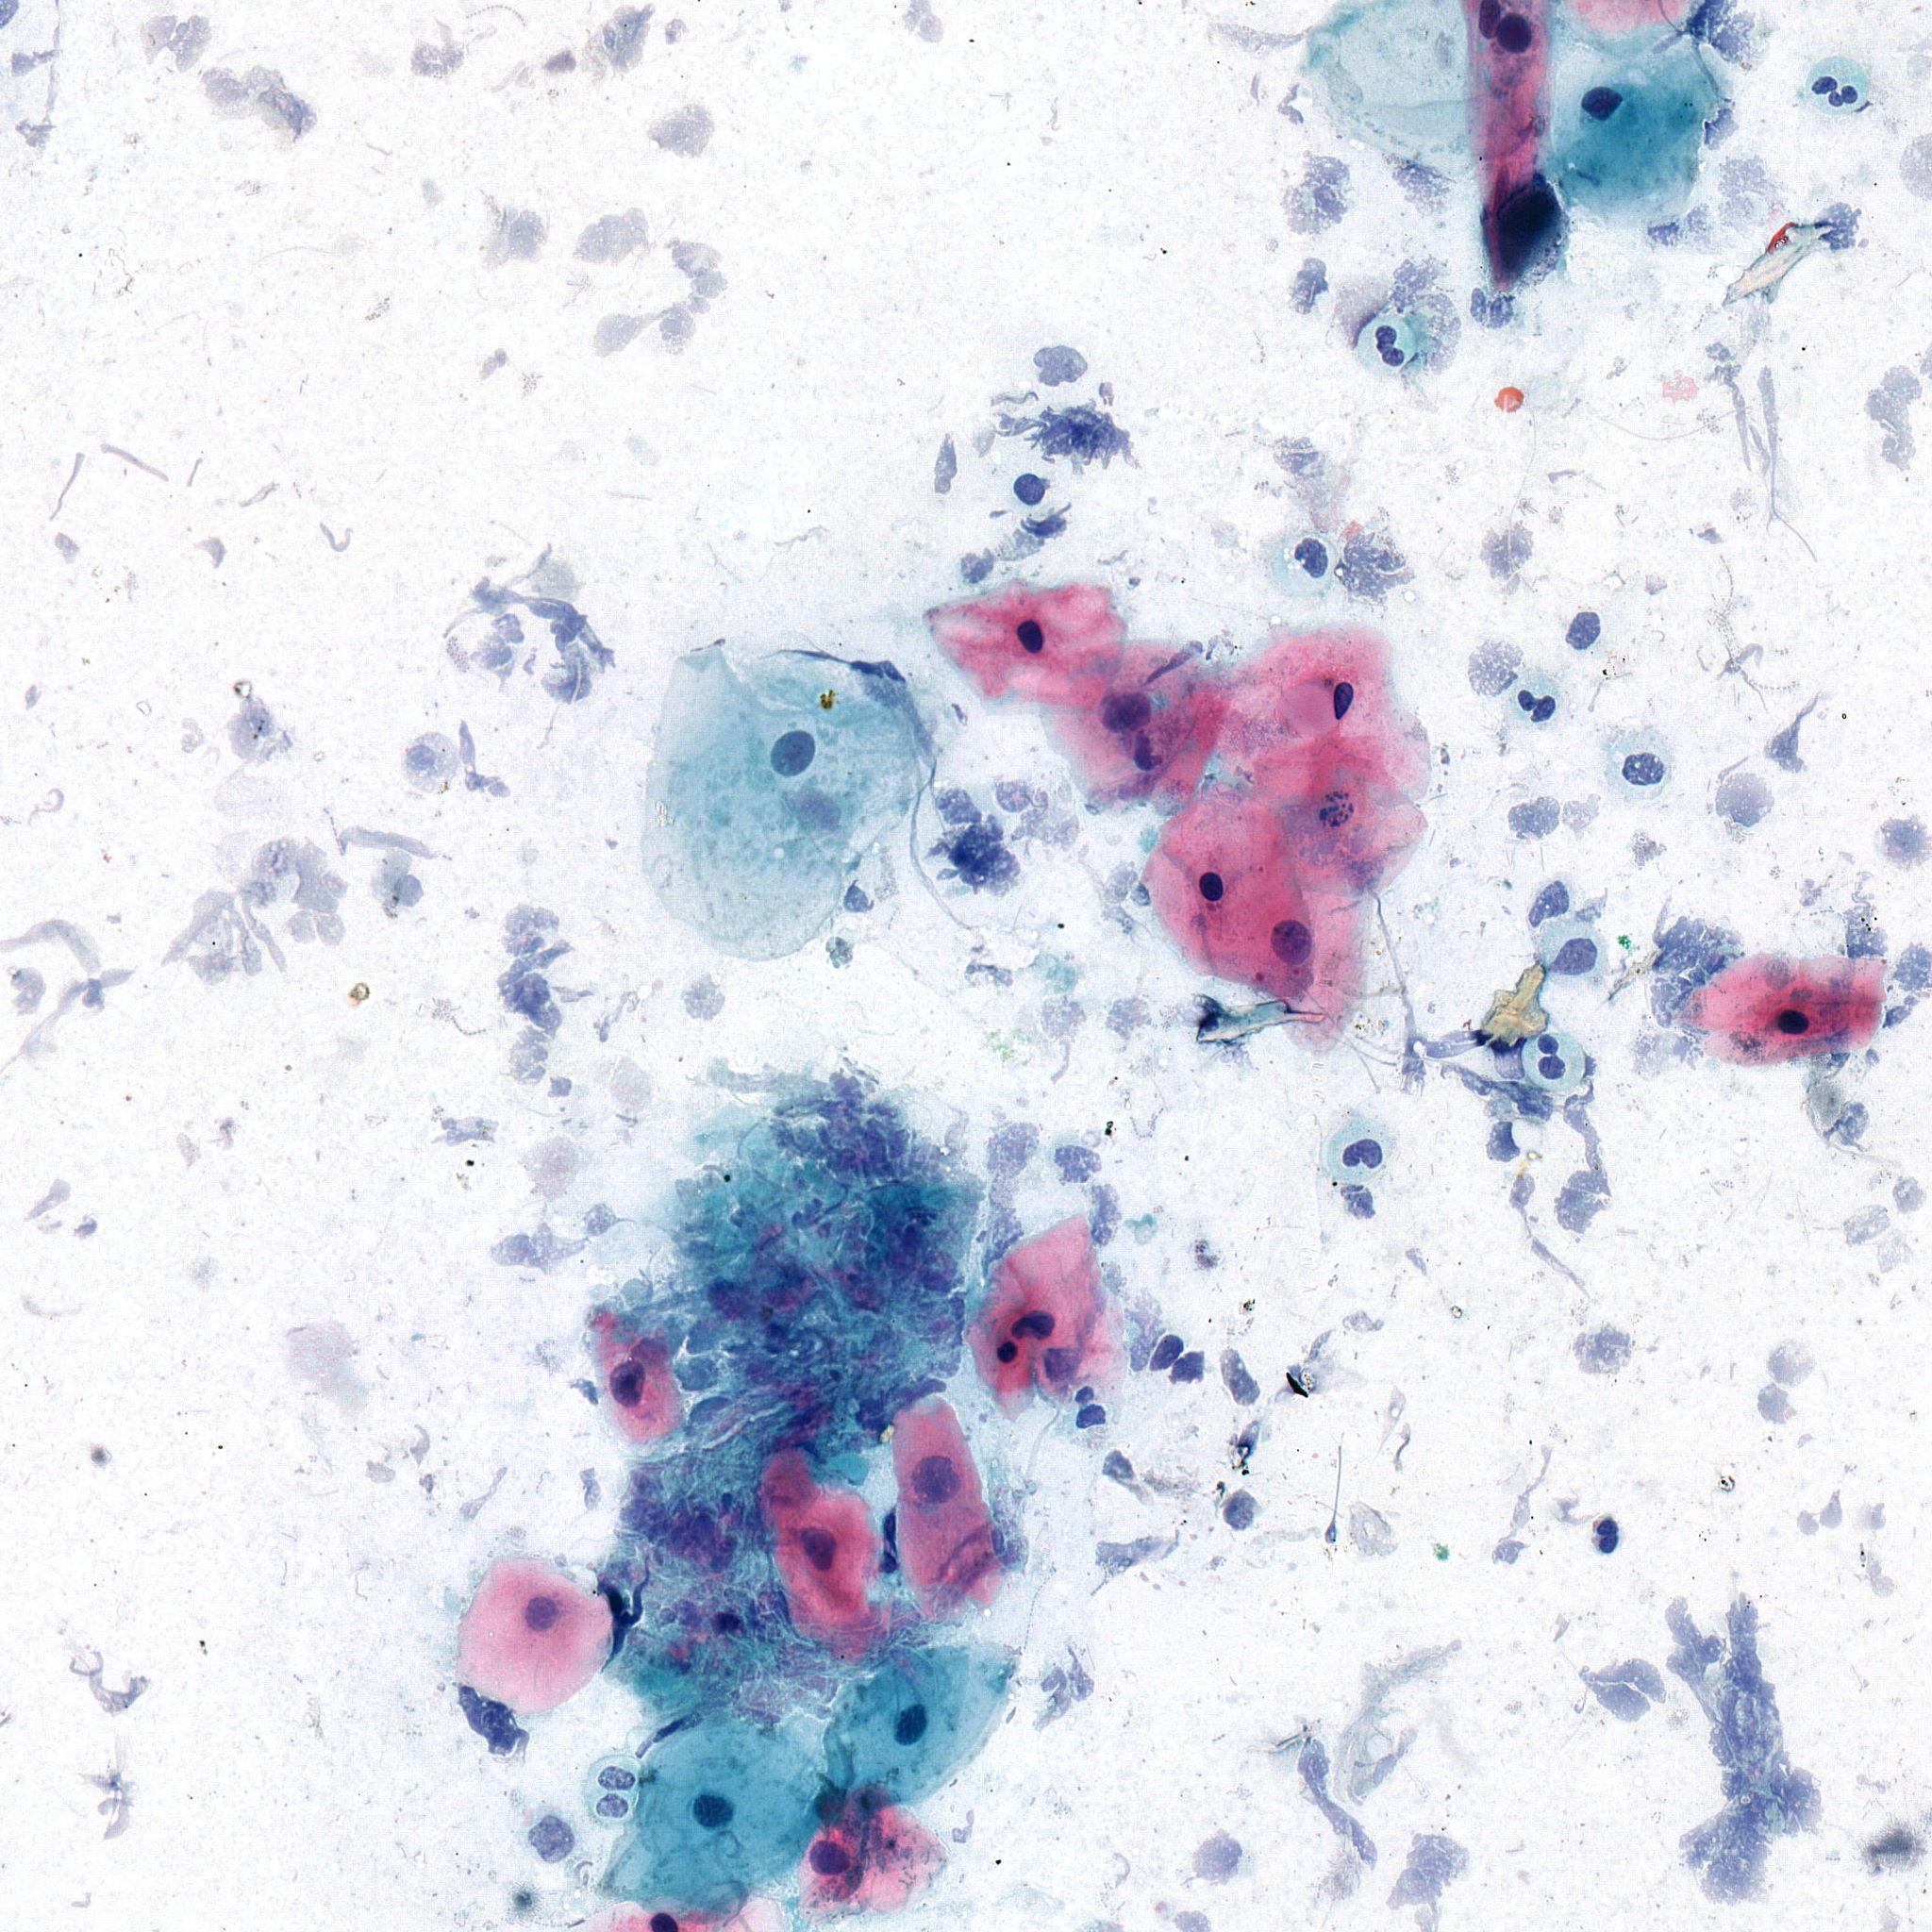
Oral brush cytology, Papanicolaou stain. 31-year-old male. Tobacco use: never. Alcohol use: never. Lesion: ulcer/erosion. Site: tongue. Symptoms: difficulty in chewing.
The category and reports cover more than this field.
The sample was graded category II or III on a scale from I to IV: changes from mild to suspicious, short of a definite malignant diagnosis.
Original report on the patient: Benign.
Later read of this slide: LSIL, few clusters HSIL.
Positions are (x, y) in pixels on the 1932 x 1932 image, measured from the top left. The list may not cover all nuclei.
Nuclei: (1489, 19); (1514, 33); (1602, 104); (1030, 636); (1343, 701); (1125, 712); (792, 753); (813, 811); (1211, 887); (1291, 942); (1792, 1022); (1033, 1324); (1063, 1365); (627, 1382); (935, 1479); (818, 1549); (542, 1614); (910, 1724); (713, 1811); (829, 1857); (664, 1922)